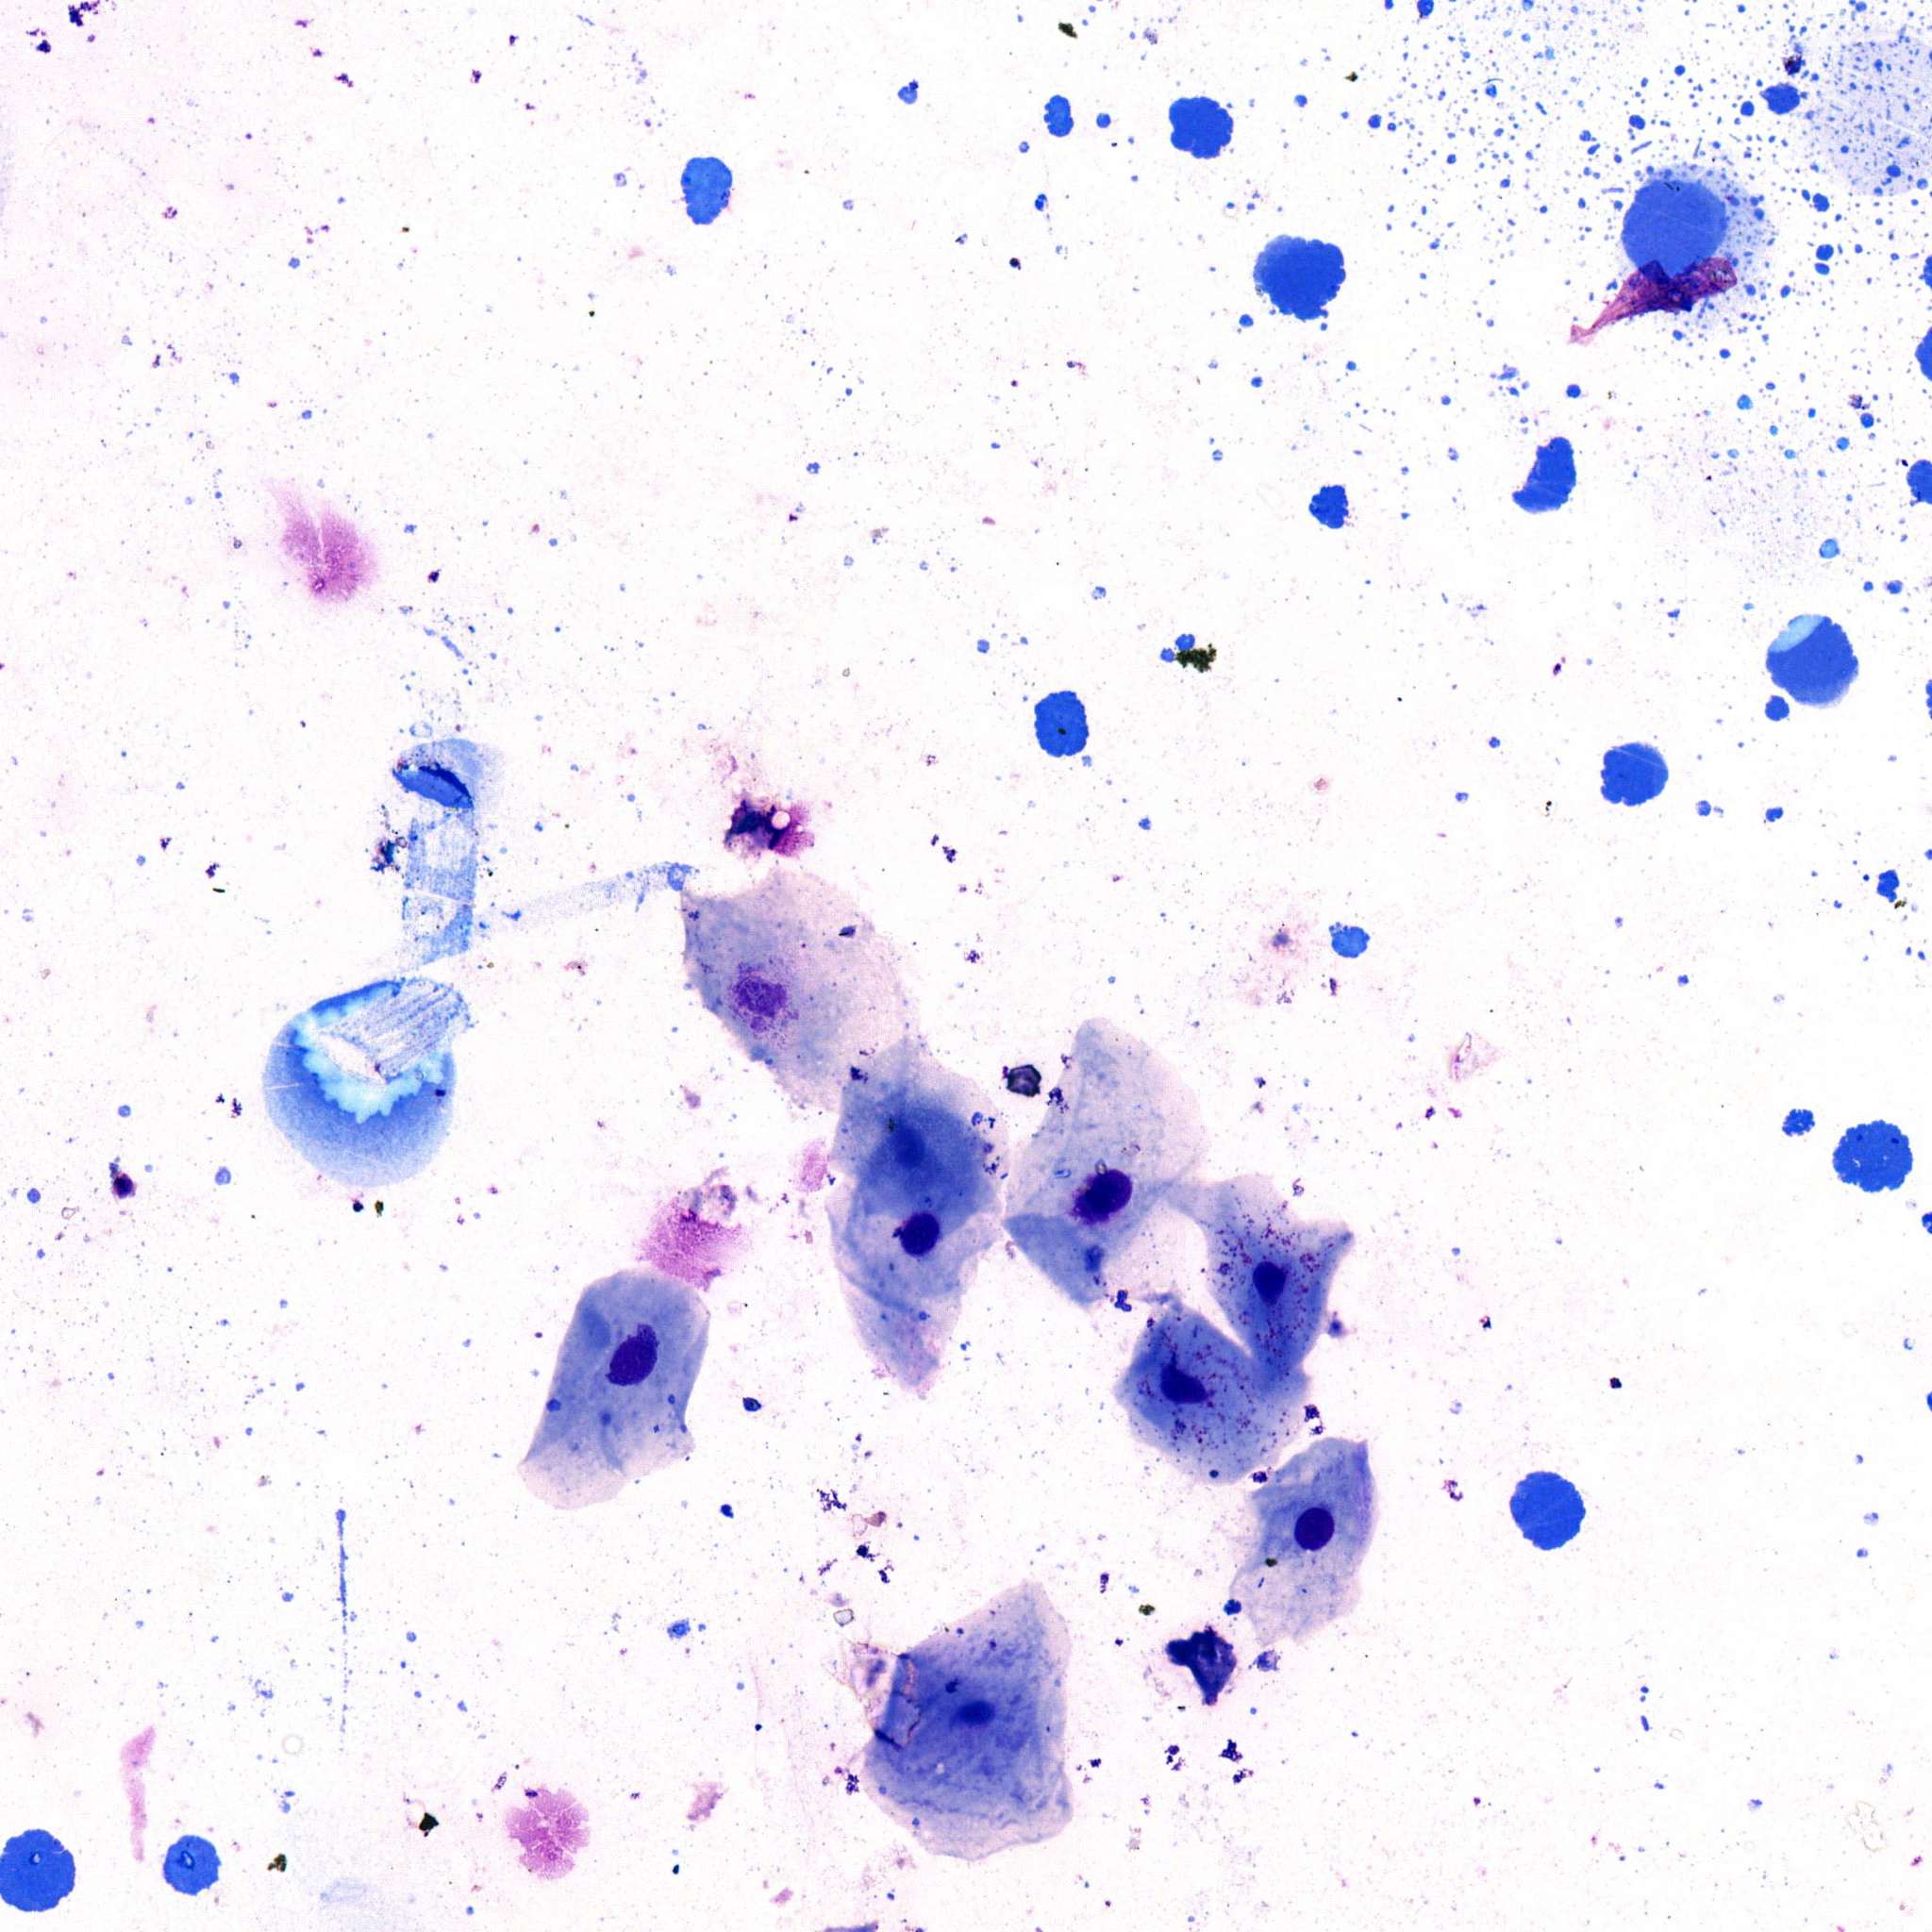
Cells brushed from the oral mucosa, May-Grünwald-Giemsa stain.
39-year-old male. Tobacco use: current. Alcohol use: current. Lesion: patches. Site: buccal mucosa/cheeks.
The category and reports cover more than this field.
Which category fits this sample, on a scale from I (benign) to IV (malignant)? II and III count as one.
Category I: benign squamous cells without atypia.
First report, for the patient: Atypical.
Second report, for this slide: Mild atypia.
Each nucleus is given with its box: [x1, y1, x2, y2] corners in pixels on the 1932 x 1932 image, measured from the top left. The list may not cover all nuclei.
Nuclei: [736, 975, 788, 1019]; [892, 1124, 924, 1166]; [1073, 1162, 1132, 1224]; [892, 1212, 940, 1257]; [1252, 1260, 1285, 1301]; [605, 1324, 658, 1385]; [1159, 1354, 1208, 1405]; [1293, 1507, 1334, 1550]; [951, 1700, 994, 1725]